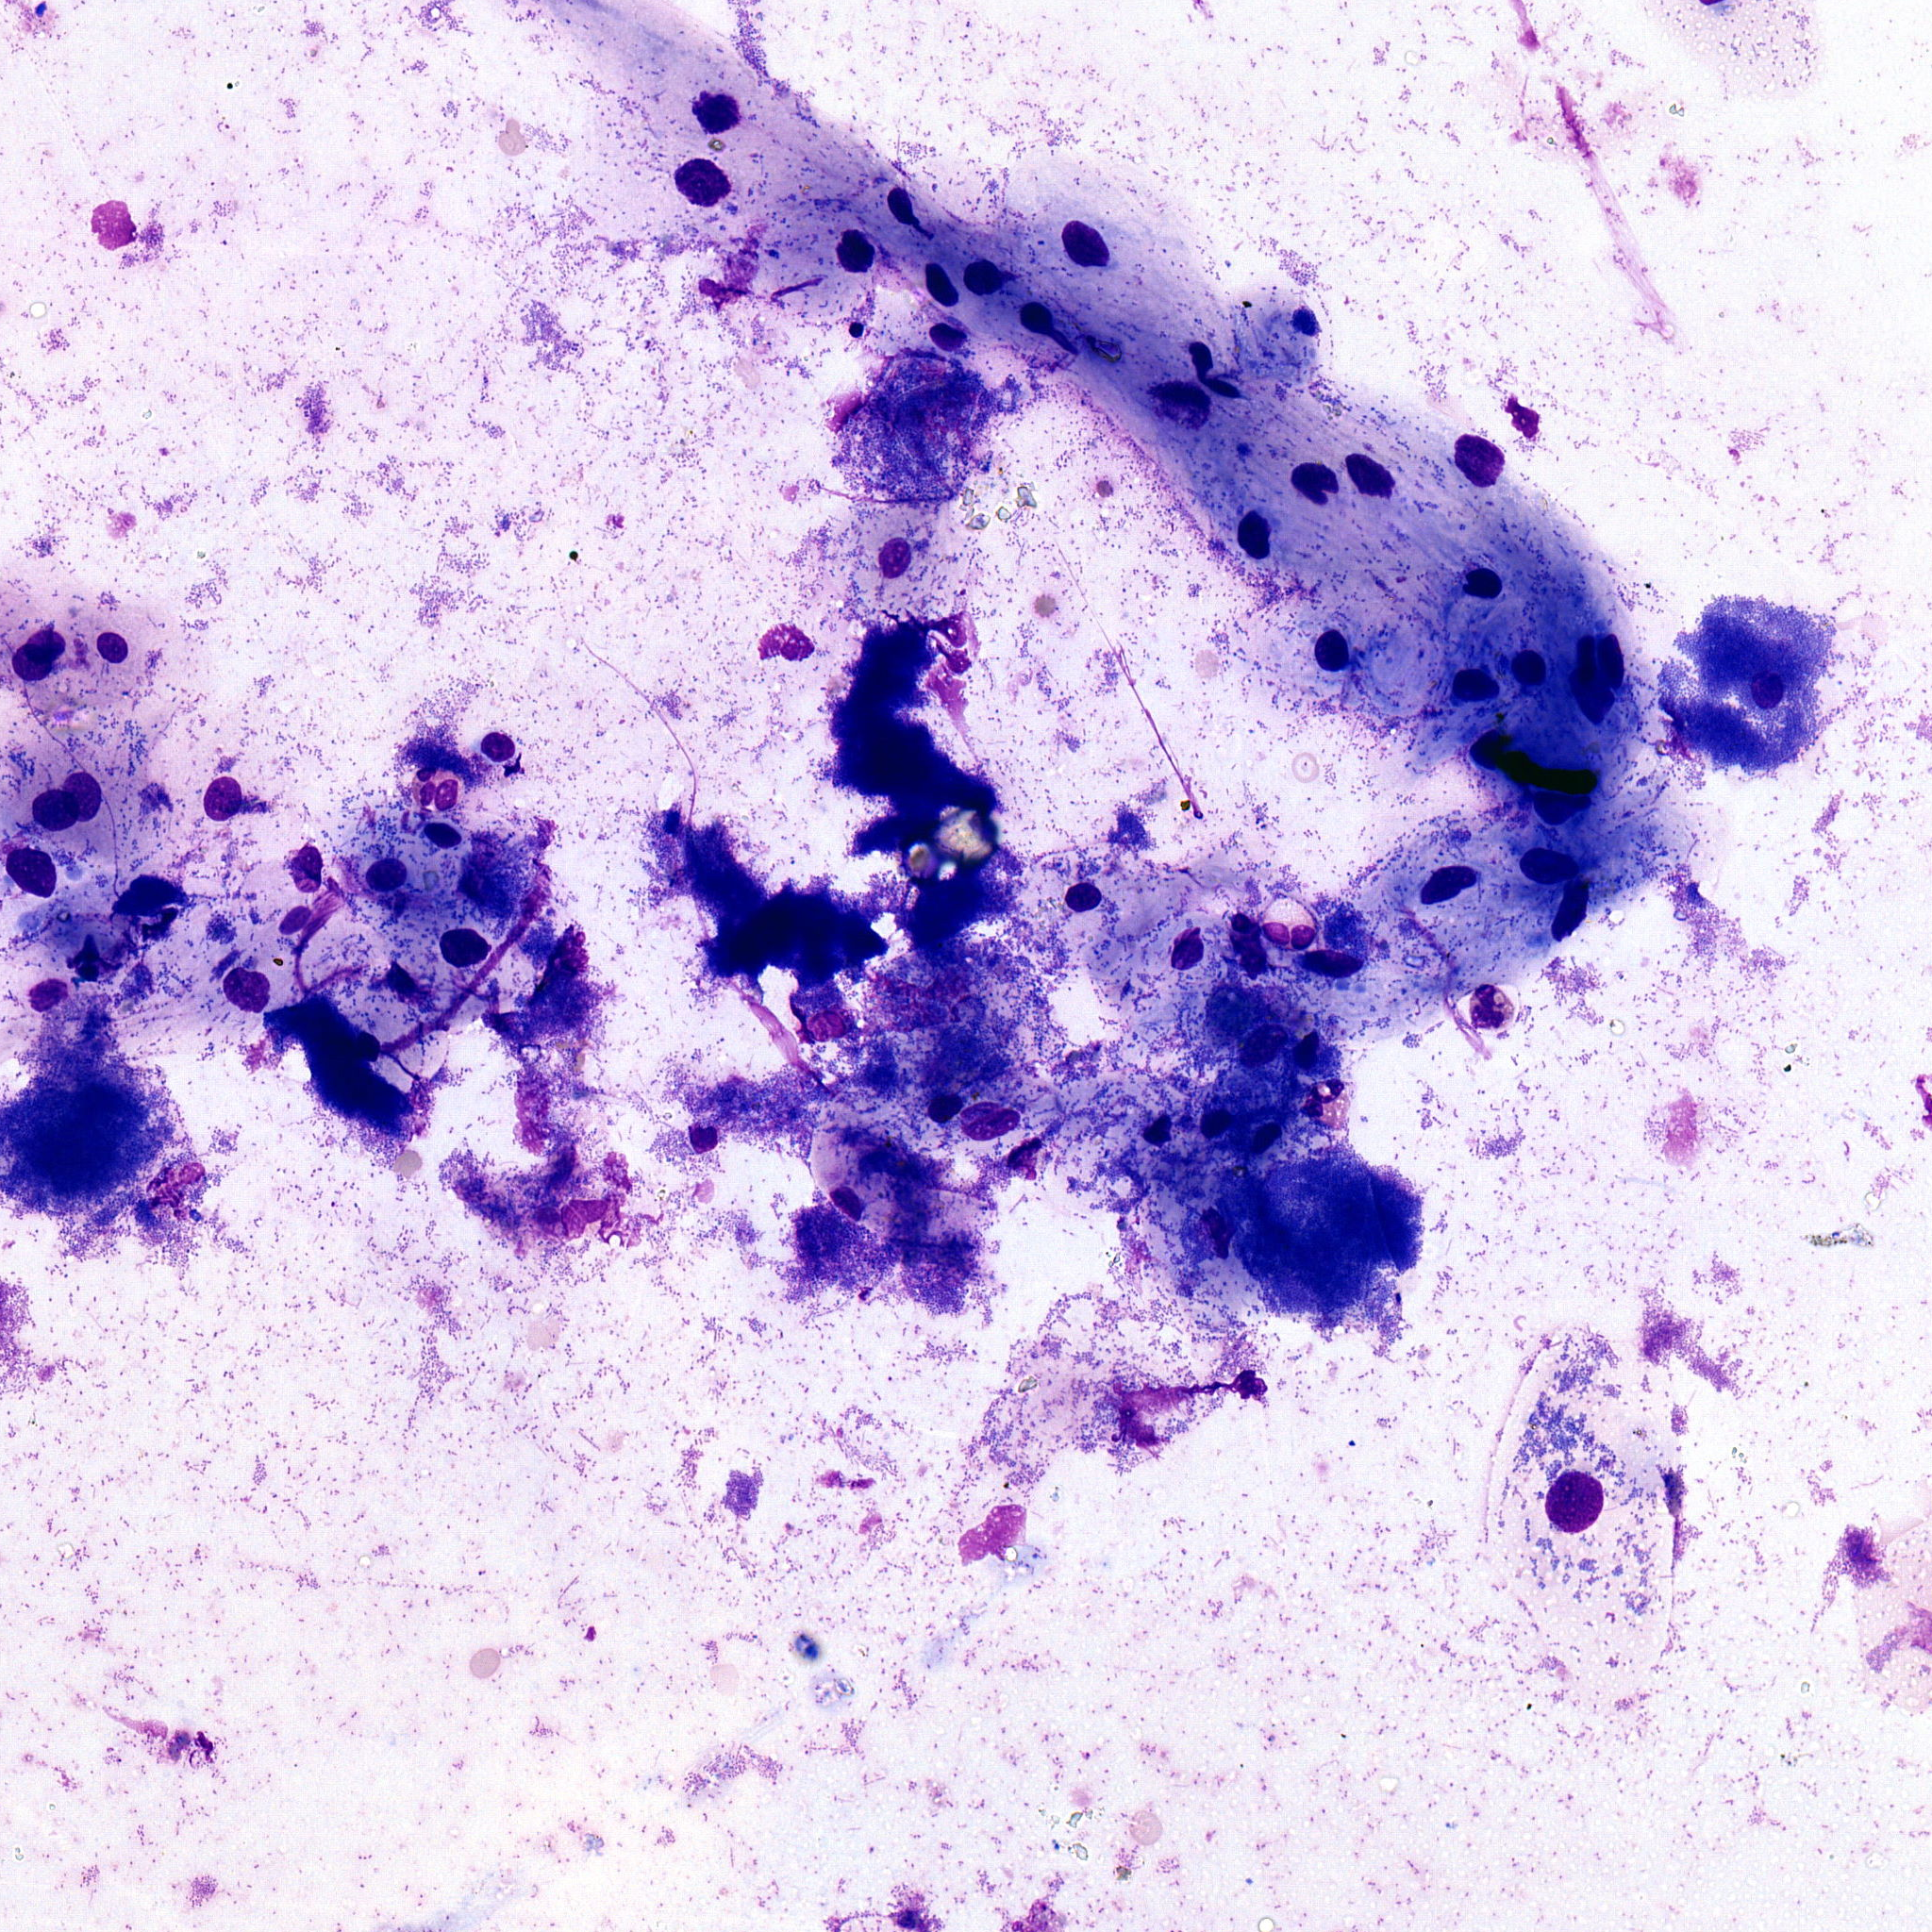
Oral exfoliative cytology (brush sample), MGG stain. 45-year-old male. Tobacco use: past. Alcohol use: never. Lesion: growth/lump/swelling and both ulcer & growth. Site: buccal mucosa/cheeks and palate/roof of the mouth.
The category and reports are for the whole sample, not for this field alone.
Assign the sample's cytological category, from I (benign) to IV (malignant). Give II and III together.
Category II or III: mild changes up to atypical or suspicious cells, not definitely malignant.
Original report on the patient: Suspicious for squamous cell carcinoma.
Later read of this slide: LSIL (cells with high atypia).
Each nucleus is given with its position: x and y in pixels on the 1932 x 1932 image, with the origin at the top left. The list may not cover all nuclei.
Nuclei: x=702, y=181; x=1085, y=246; x=856, y=250; x=984, y=277; x=941, y=282; x=949, y=337; x=1368, y=475; x=1253, y=535; x=894, y=558; x=1482, y=582; x=112, y=648; x=1333, y=649; x=1528, y=669; x=1477, y=686; x=497, y=747; x=82, y=797; x=222, y=799; x=56, y=809; x=443, y=835; x=1549, y=866; x=29, y=872; x=304, y=875; x=387, y=875; x=1449, y=885; x=1083, y=898; x=295, y=921; x=465, y=948; x=1187, y=955; x=246, y=990; x=49, y=995; x=1263, y=1046; x=946, y=1108; x=1218, y=1124; x=1267, y=1139; x=1574, y=1501